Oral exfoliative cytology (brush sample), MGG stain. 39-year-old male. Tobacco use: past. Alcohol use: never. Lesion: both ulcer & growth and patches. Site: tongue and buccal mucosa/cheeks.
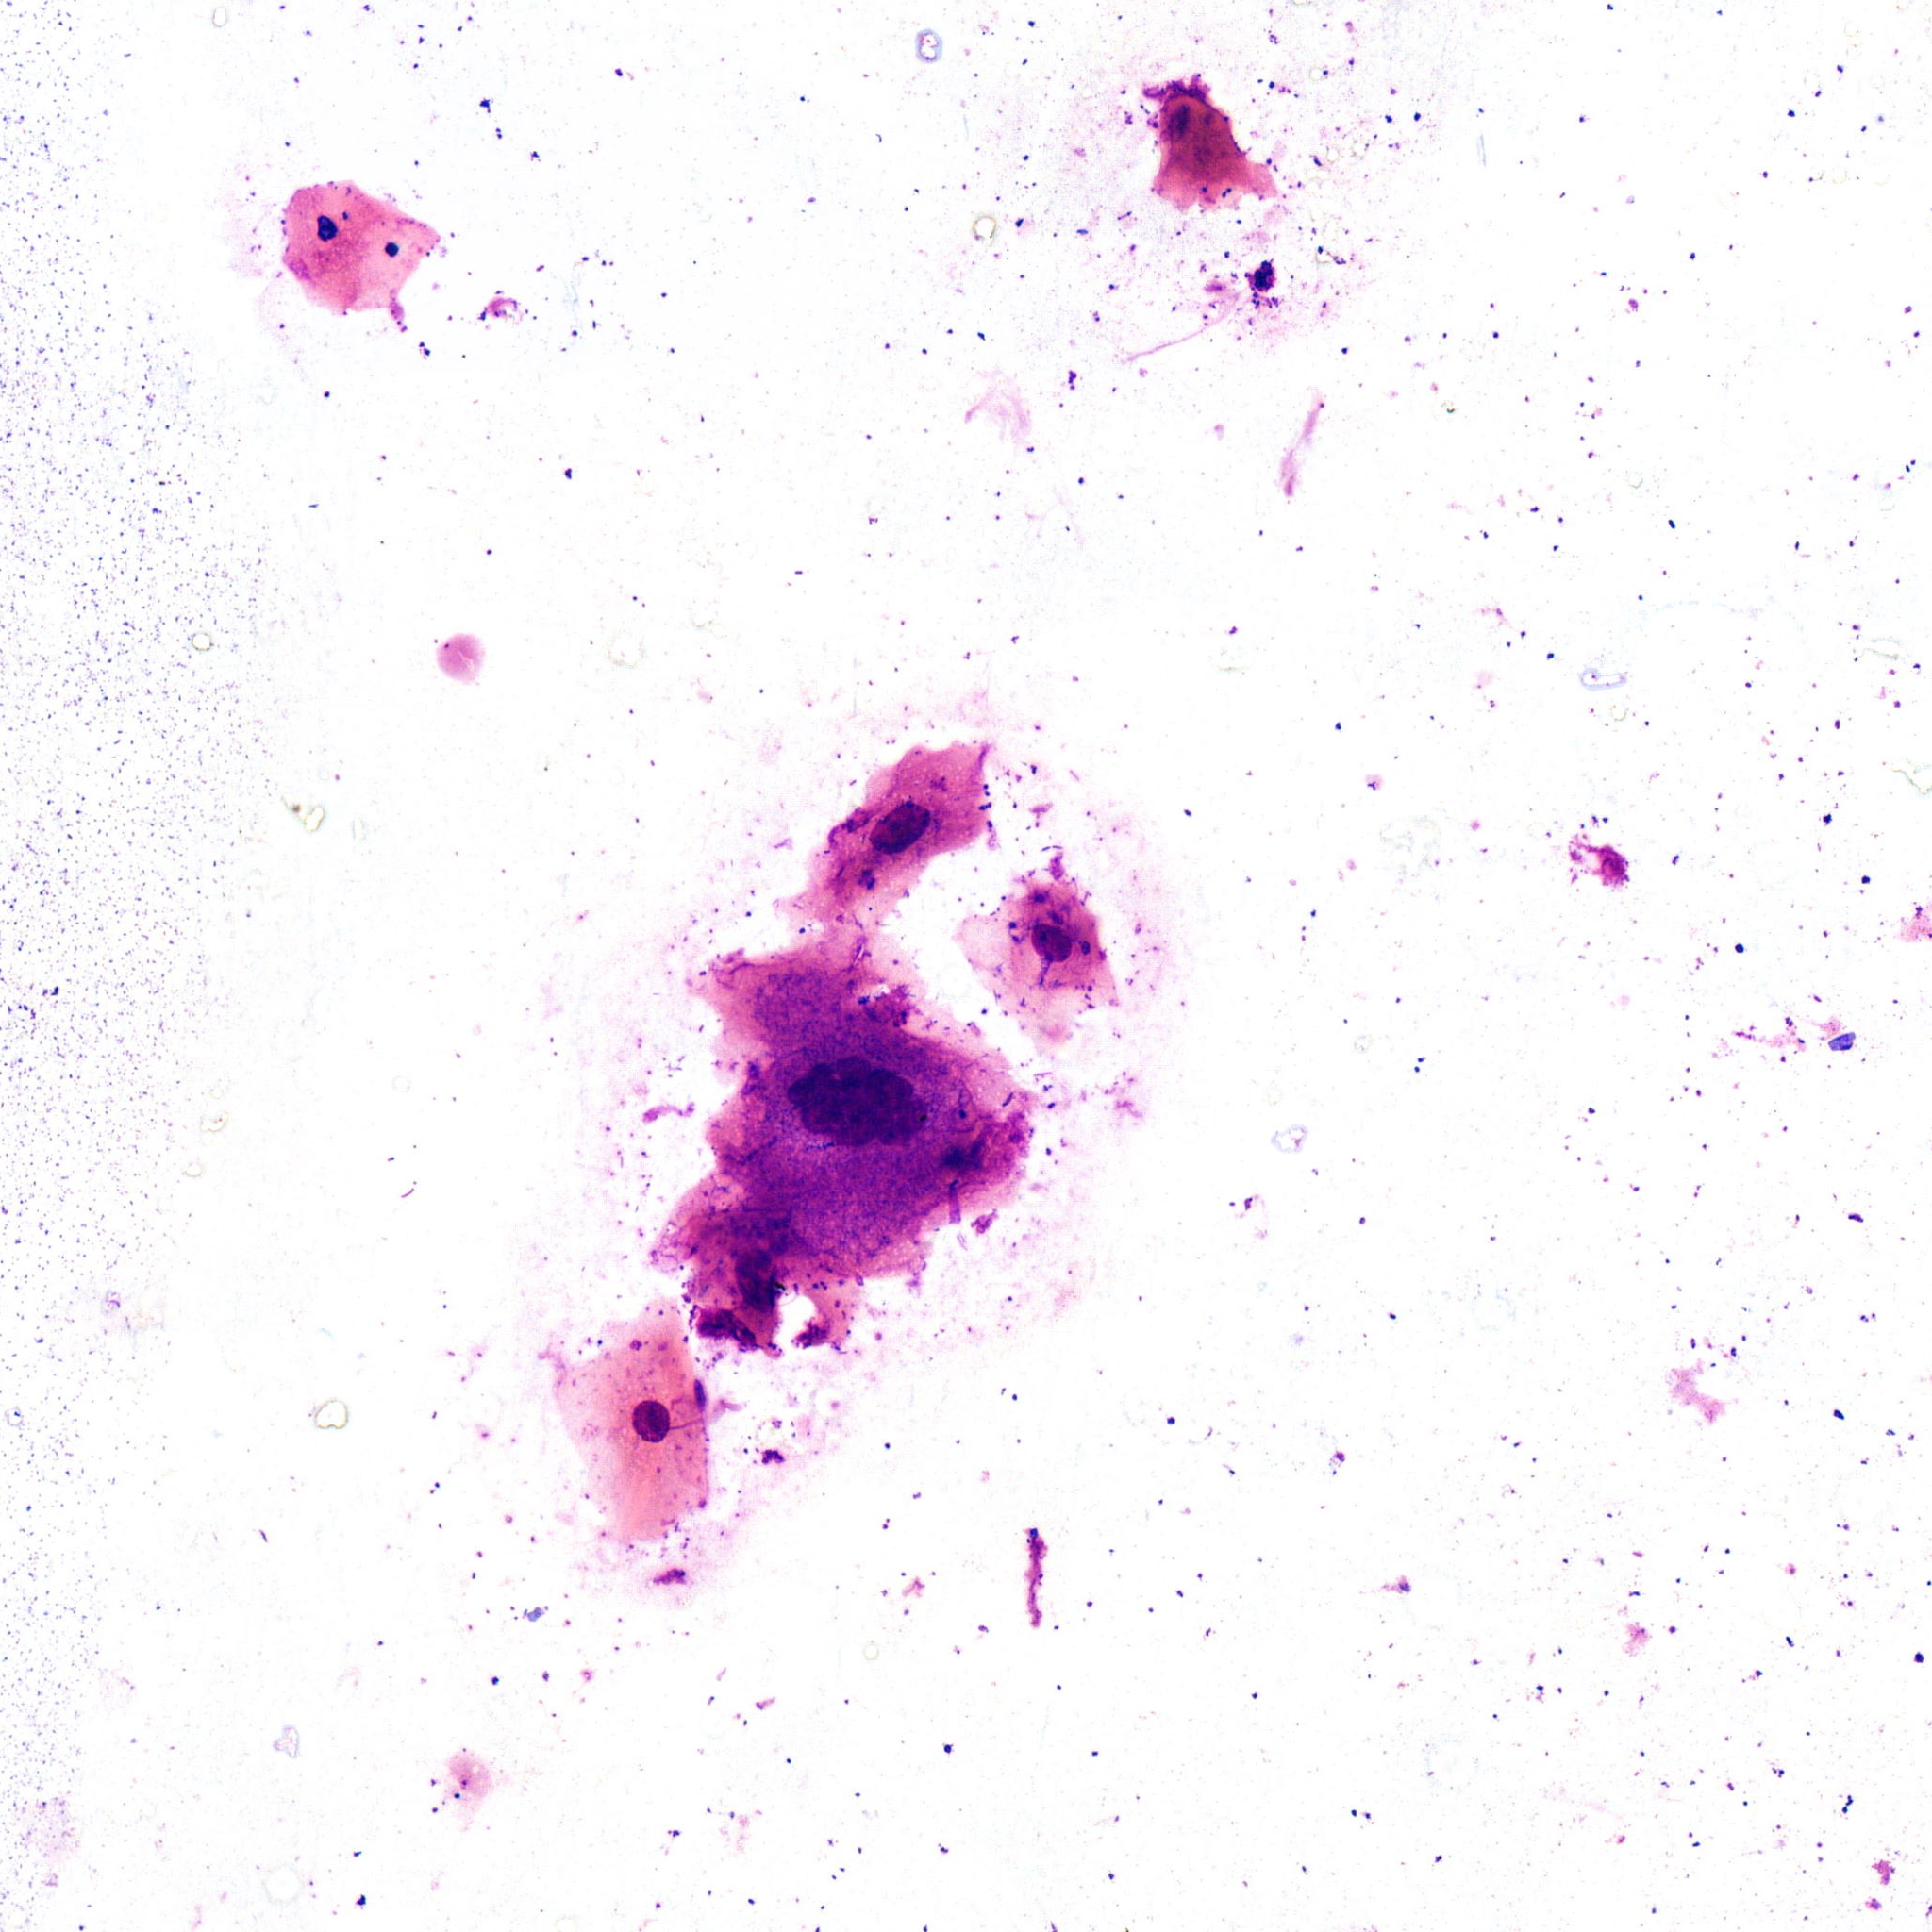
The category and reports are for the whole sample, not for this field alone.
The sample was graded category IV on a scale from I to IV: malignant cells with marked atypia.
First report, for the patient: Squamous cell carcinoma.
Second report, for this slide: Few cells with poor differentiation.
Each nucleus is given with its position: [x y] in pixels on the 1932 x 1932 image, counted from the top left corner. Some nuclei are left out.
Nuclei: [1178 124]; [327 228]; [899 827]; [1051 943]; [857 1101]; [757 1281]; [650 1422]